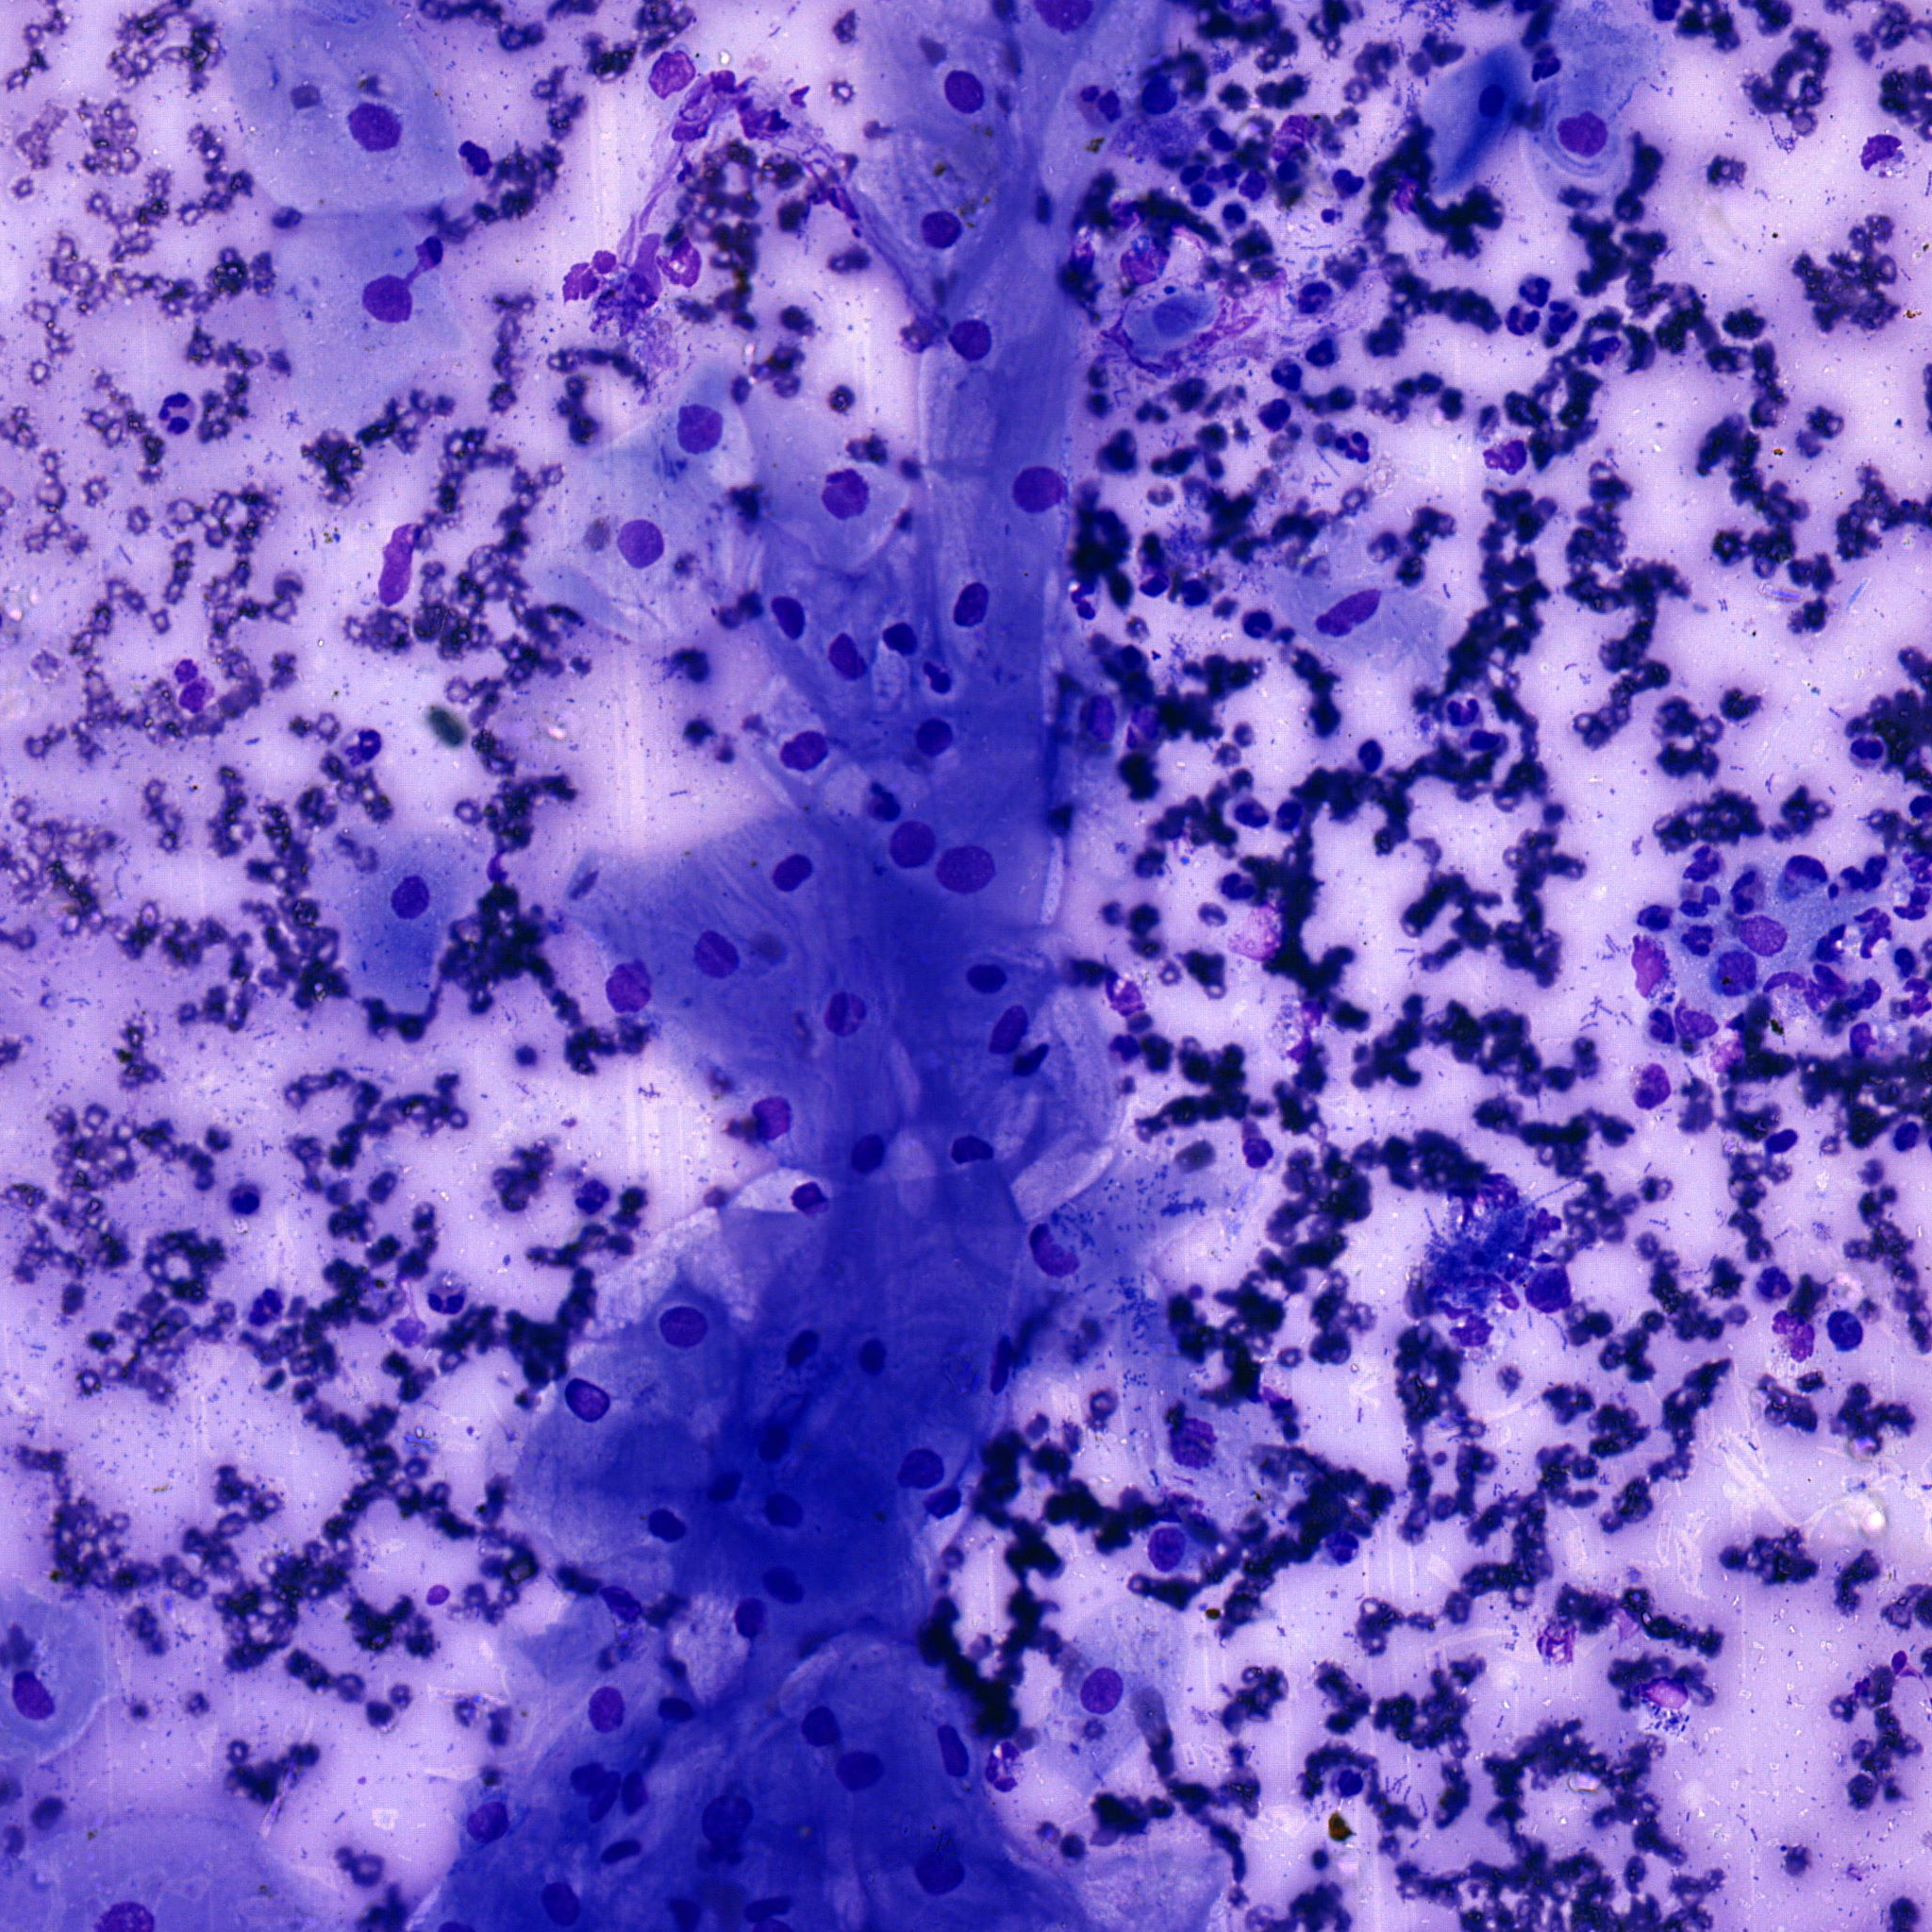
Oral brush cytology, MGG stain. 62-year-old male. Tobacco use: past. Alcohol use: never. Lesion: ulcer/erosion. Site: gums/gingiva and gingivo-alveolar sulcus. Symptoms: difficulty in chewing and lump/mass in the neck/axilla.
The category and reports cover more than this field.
The sample was graded category IV on a scale from I to IV: malignant cells.
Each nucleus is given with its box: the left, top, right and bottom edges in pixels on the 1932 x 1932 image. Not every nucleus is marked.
Nuclei: left=944, top=70, right=984, bottom=113; left=1477, top=84, right=1503, bottom=116; left=347, top=103, right=400, bottom=151; left=921, top=210, right=961, bottom=248; left=362, top=274, right=412, bottom=322; left=948, top=320, right=991, bottom=360; left=678, top=406, right=723, bottom=453; left=1012, top=465, right=1067, bottom=512; left=822, top=469, right=869, bottom=519; left=616, top=520, right=663, bottom=568; left=954, top=582, right=988, bottom=626; left=828, top=633, right=868, bottom=680; left=914, top=717, right=953, bottom=757; left=780, top=730, right=828, bottom=771; left=890, top=822, right=935, bottom=868; left=938, top=844, right=996, bottom=894; left=771, top=853, right=811, bottom=891; left=391, top=874, right=429, bottom=918; left=693, top=930, right=740, bottom=977; left=968, top=964, right=1007, bottom=992; left=825, top=993, right=864, bottom=1036; left=991, top=1008, right=1026, bottom=1052; left=852, top=1136, right=882, bottom=1171; left=659, top=1307, right=707, bottom=1347; left=861, top=1341, right=886, bottom=1374; left=564, top=1378, right=609, bottom=1421; left=757, top=1423, right=791, bottom=1461; left=896, top=1449, right=943, bottom=1489; left=762, top=1491, right=803, bottom=1527; left=648, top=1508, right=686, bottom=1541; left=1080, top=1667, right=1122, bottom=1713; left=12, top=1671, right=56, bottom=1722; left=588, top=1687, right=625, bottom=1732; left=937, top=1724, right=968, bottom=1777; left=835, top=1751, right=883, bottom=1790; left=699, top=1795, right=753, bottom=1847; left=915, top=1851, right=965, bottom=1895; left=541, top=1882, right=579, bottom=1926
Original report on the patient: Squamous cell carcinoma.
Later read of this slide: SCC.